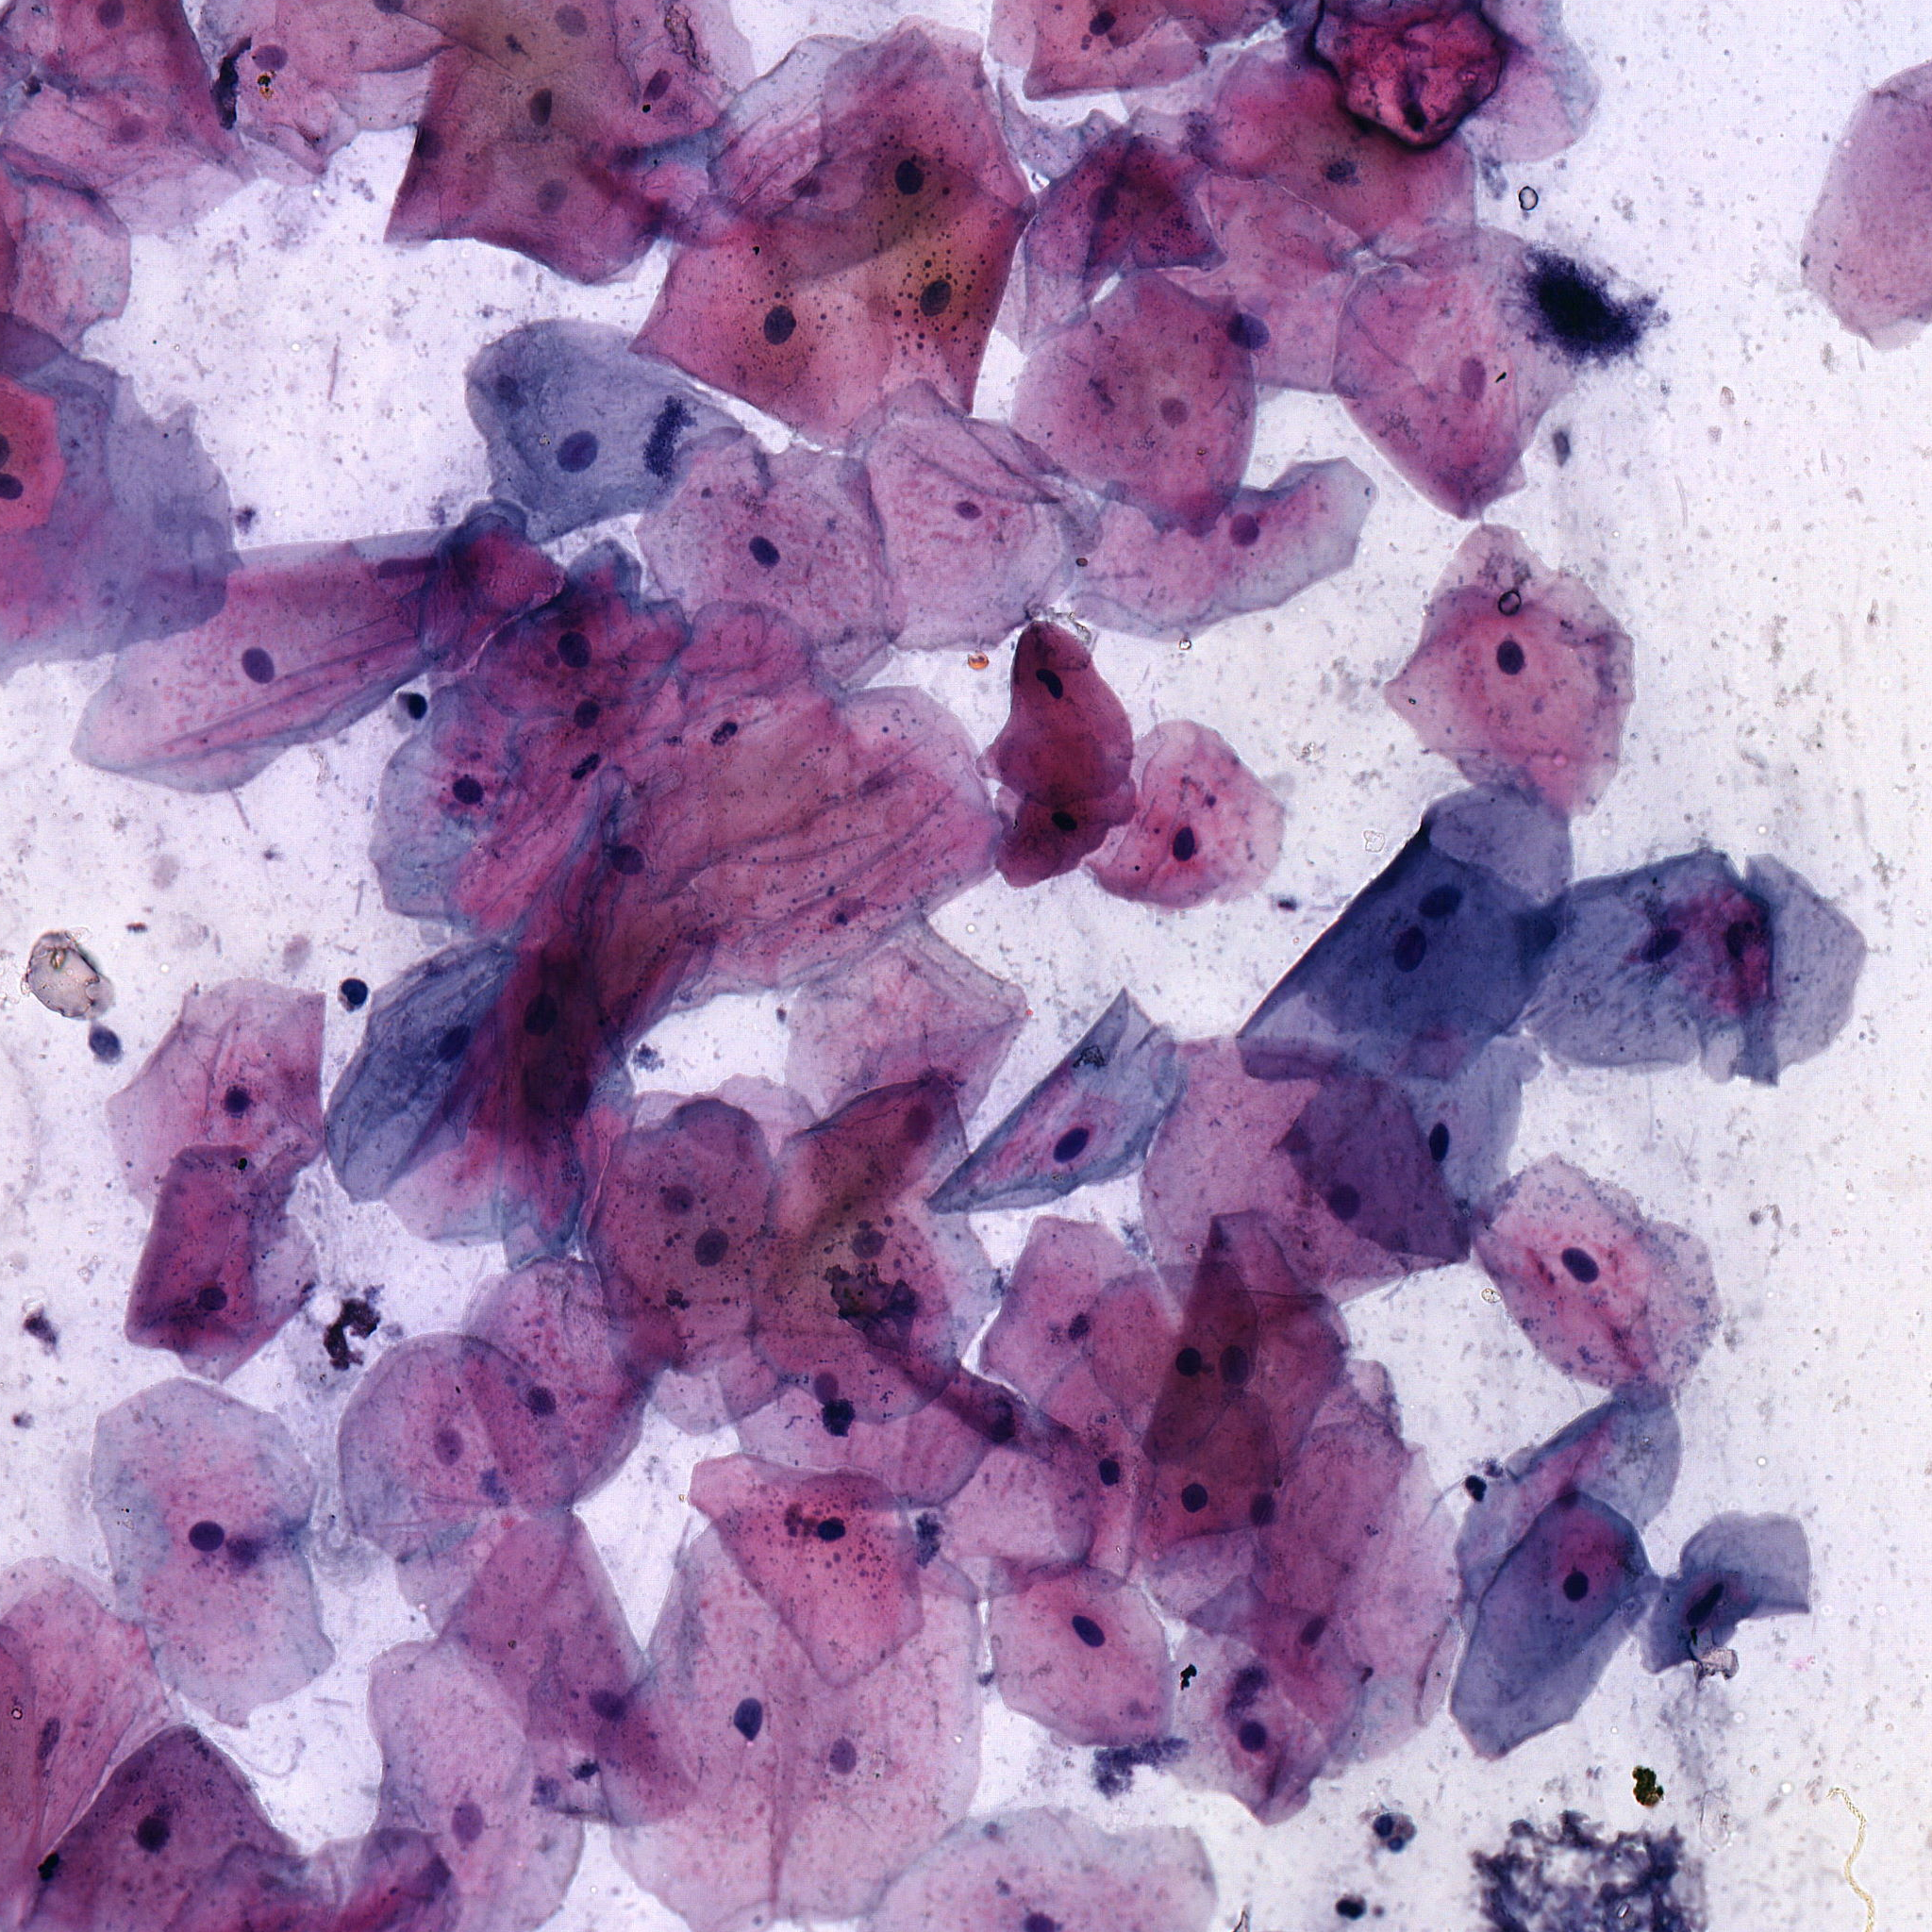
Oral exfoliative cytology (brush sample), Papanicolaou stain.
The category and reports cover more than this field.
Cytological category of the sample: I of IV, benign squamous cells without atypia.
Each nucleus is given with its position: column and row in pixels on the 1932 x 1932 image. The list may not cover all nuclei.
Nuclei: column 388, row 8; column 110, row 15; column 571, row 20; column 1103, row 23; column 269, row 58; column 540, row 107; column 130, row 131; column 1343, row 171; column 909, row 177; column 551, row 196; column 1103, row 203; column 935, row 298; column 779, row 325; column 1247, row 330; column 1473, row 380; column 1174, row 412; column 577, row 451; column 11, row 487; column 967, row 510; column 1245, row 529; column 765, row 551; column 574, row 650; column 1510, row 658; column 258, row 665; column 1049, row 684; column 586, row 713; column 467, row 790; column 1064, row 820; column 1184, row 844; column 628, row 861; column 1441, row 901; column 1739, row 939; column 1662, row 945; column 1411, row 948; column 540, row 1014; column 454, row 1042; column 236, row 1102; column 918, row 1123; column 1438, row 1142; column 1072, row 1145; column 680, row 1200; column 1345, row 1203; column 870, row 1245; column 711, row 1248; column 1581, row 1264; column 212, row 1299; column 1081, row 1326; column 1189, row 1362; column 1235, row 1365; column 825, row 1388; column 542, row 1402; column 449, row 1447; column 1108, row 1471; column 1569, row 1494; column 1194, row 1497; column 1262, row 1508; column 832, row 1528; column 207, row 1535; column 1576, row 1587; column 1313, row 1631; column 1088, row 1631; column 608, row 1705; column 748, row 1718; column 1252, row 1736; column 49, row 1737; column 844, row 1756; column 467, row 1824; column 156, row 1834; column 1040, row 1922
Patient's initial cytology report: Normal.
Review of this slide: NILM.